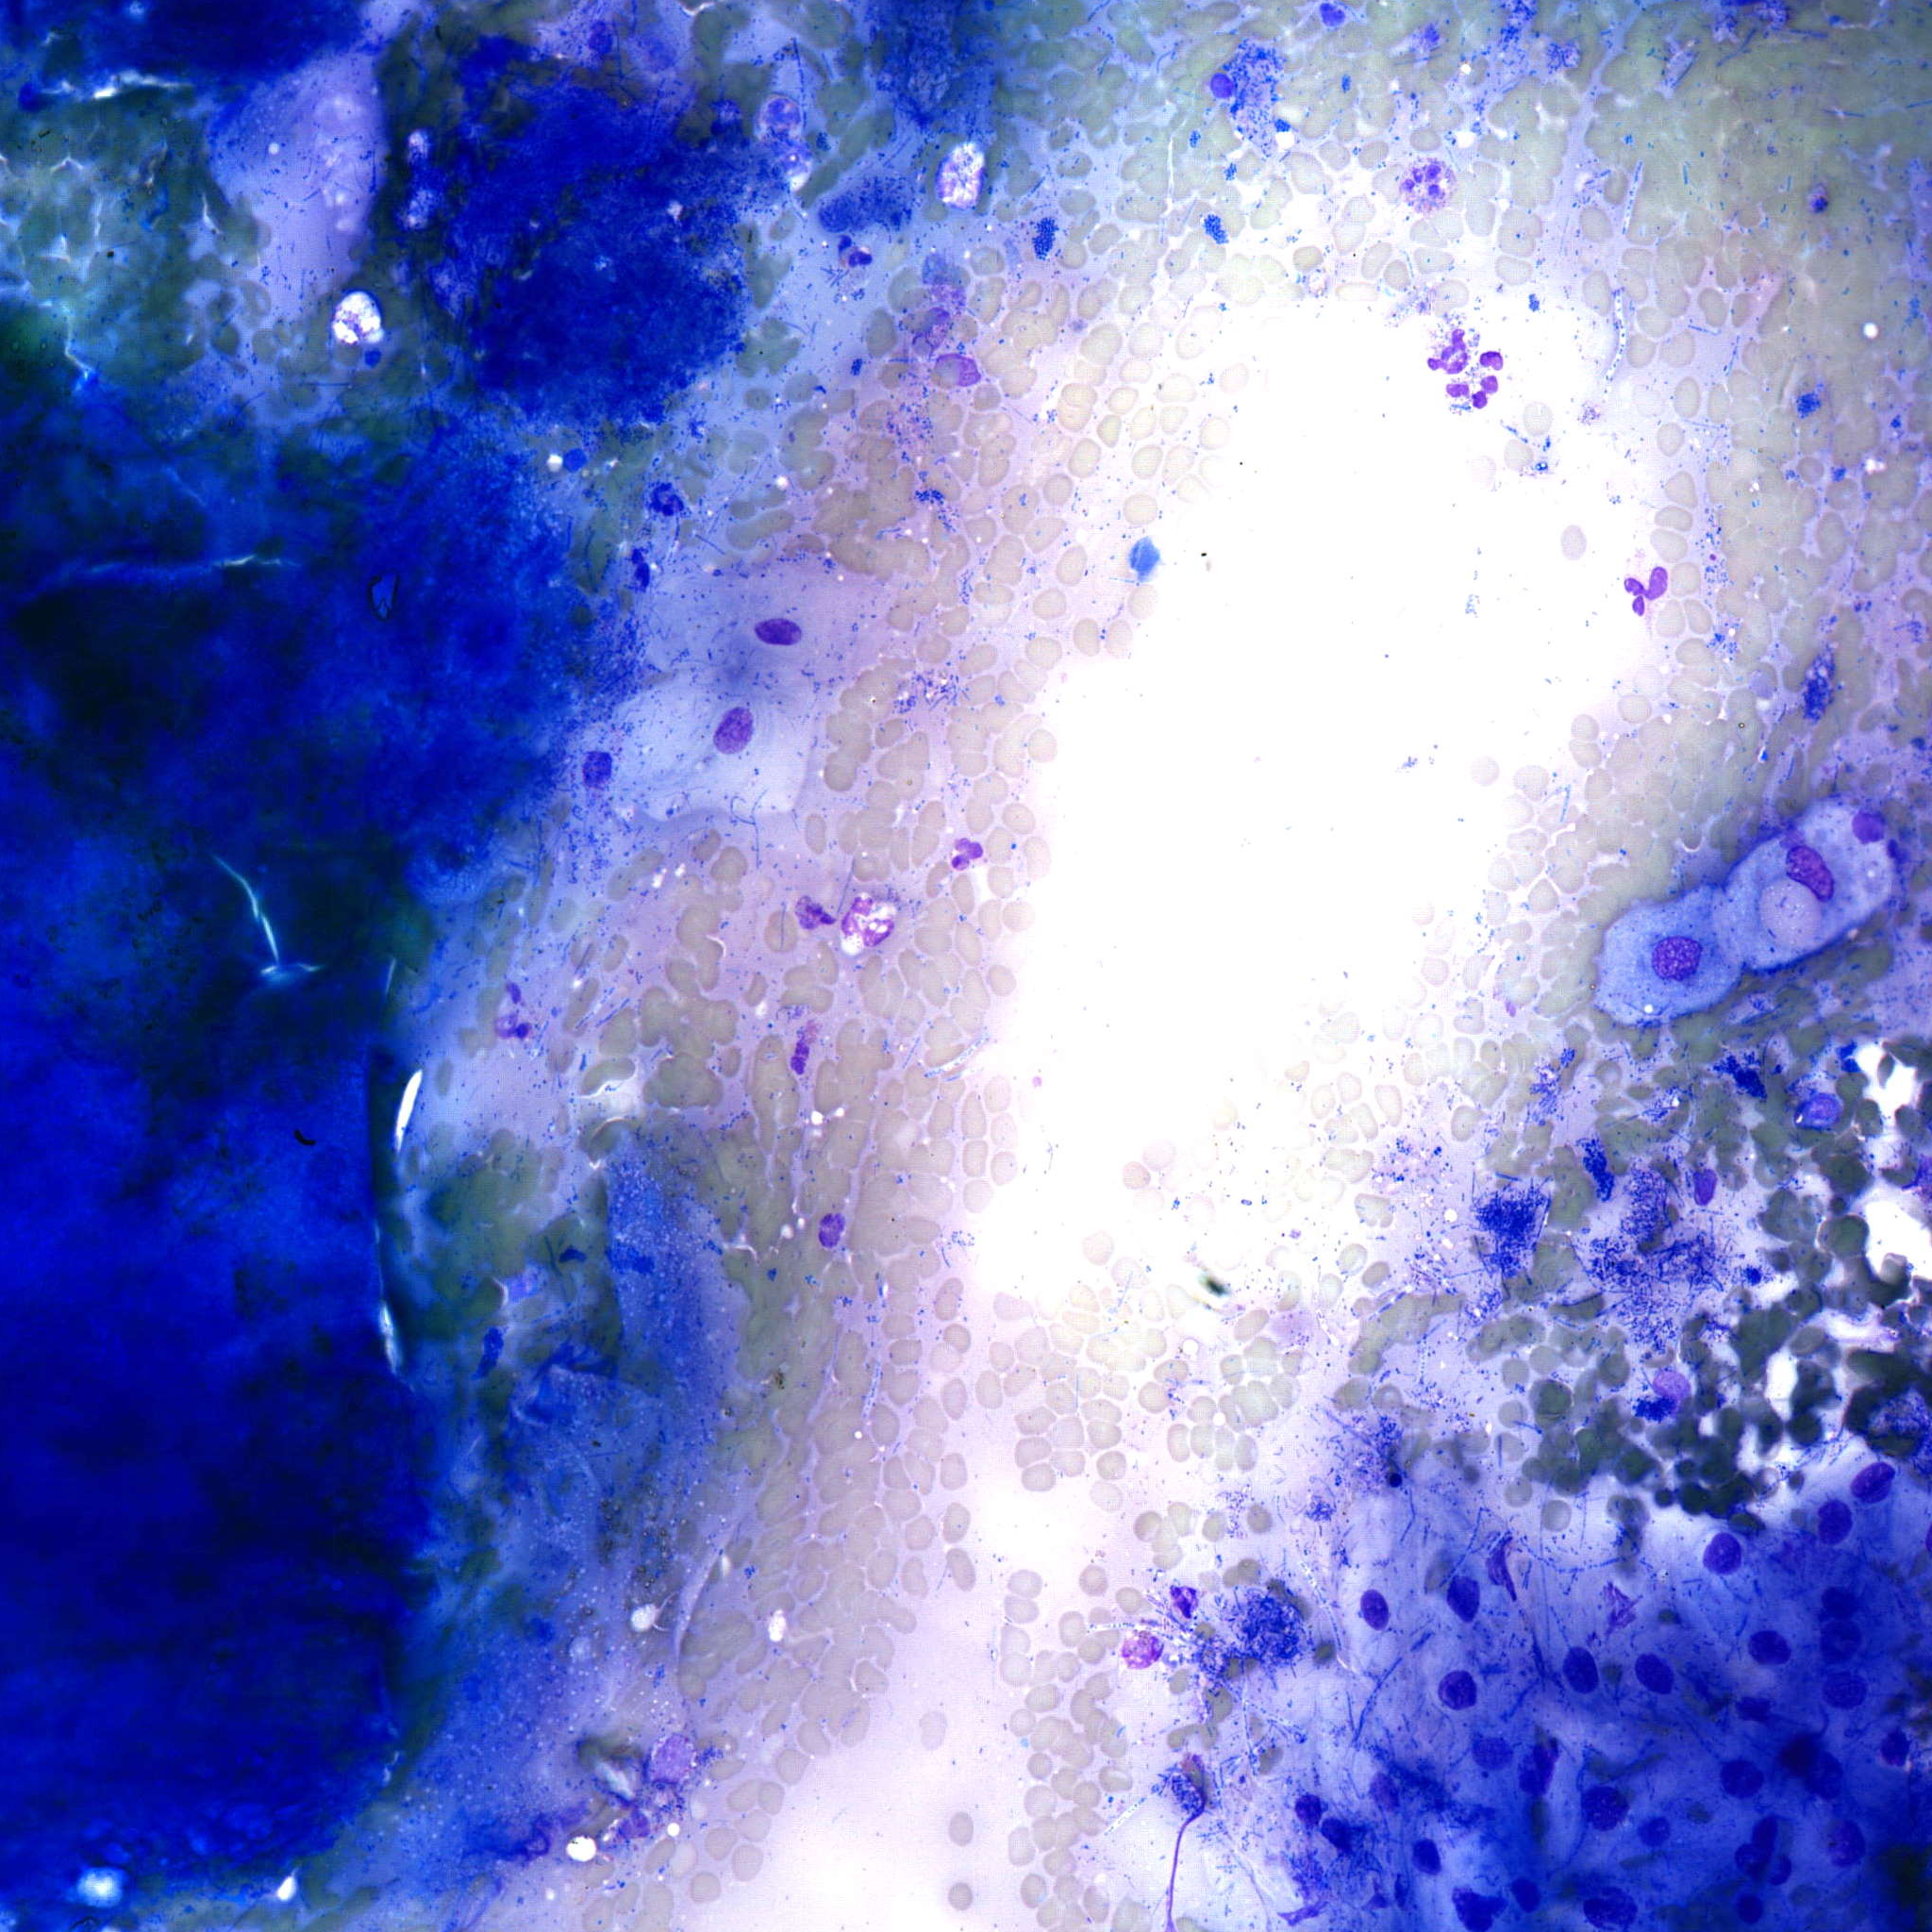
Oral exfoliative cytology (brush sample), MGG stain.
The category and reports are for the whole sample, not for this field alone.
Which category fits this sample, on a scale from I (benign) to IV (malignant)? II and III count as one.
Category II or III: changes from mild to suspicious, short of a definite malignant diagnosis.
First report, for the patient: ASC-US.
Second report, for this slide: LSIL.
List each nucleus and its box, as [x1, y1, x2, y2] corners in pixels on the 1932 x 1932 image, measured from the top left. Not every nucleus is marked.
Nuclei: [1851, 1461, 1895, 1503]; [1816, 1499, 1853, 1545]; [1702, 1532, 1743, 1575]; [1446, 1575, 1479, 1621]; [1820, 1587, 1857, 1621]; [1358, 1589, 1390, 1629]; [1820, 1621, 1861, 1663]; [1747, 1629, 1790, 1665]; [1561, 1646, 1599, 1693]; [1634, 1654, 1674, 1694]; [1823, 1670, 1866, 1708]; [1438, 1670, 1477, 1709]; [1878, 1728, 1910, 1767]; [1471, 1735, 1512, 1772]; [1720, 1759, 1765, 1798]; [1581, 1785, 1628, 1830]; [1296, 1795, 1321, 1825]; [1638, 1816, 1671, 1847]; [1825, 1818, 1866, 1866]; [1411, 1838, 1441, 1875]; [1510, 1877, 1541, 1911]; [1735, 1892, 1764, 1924]